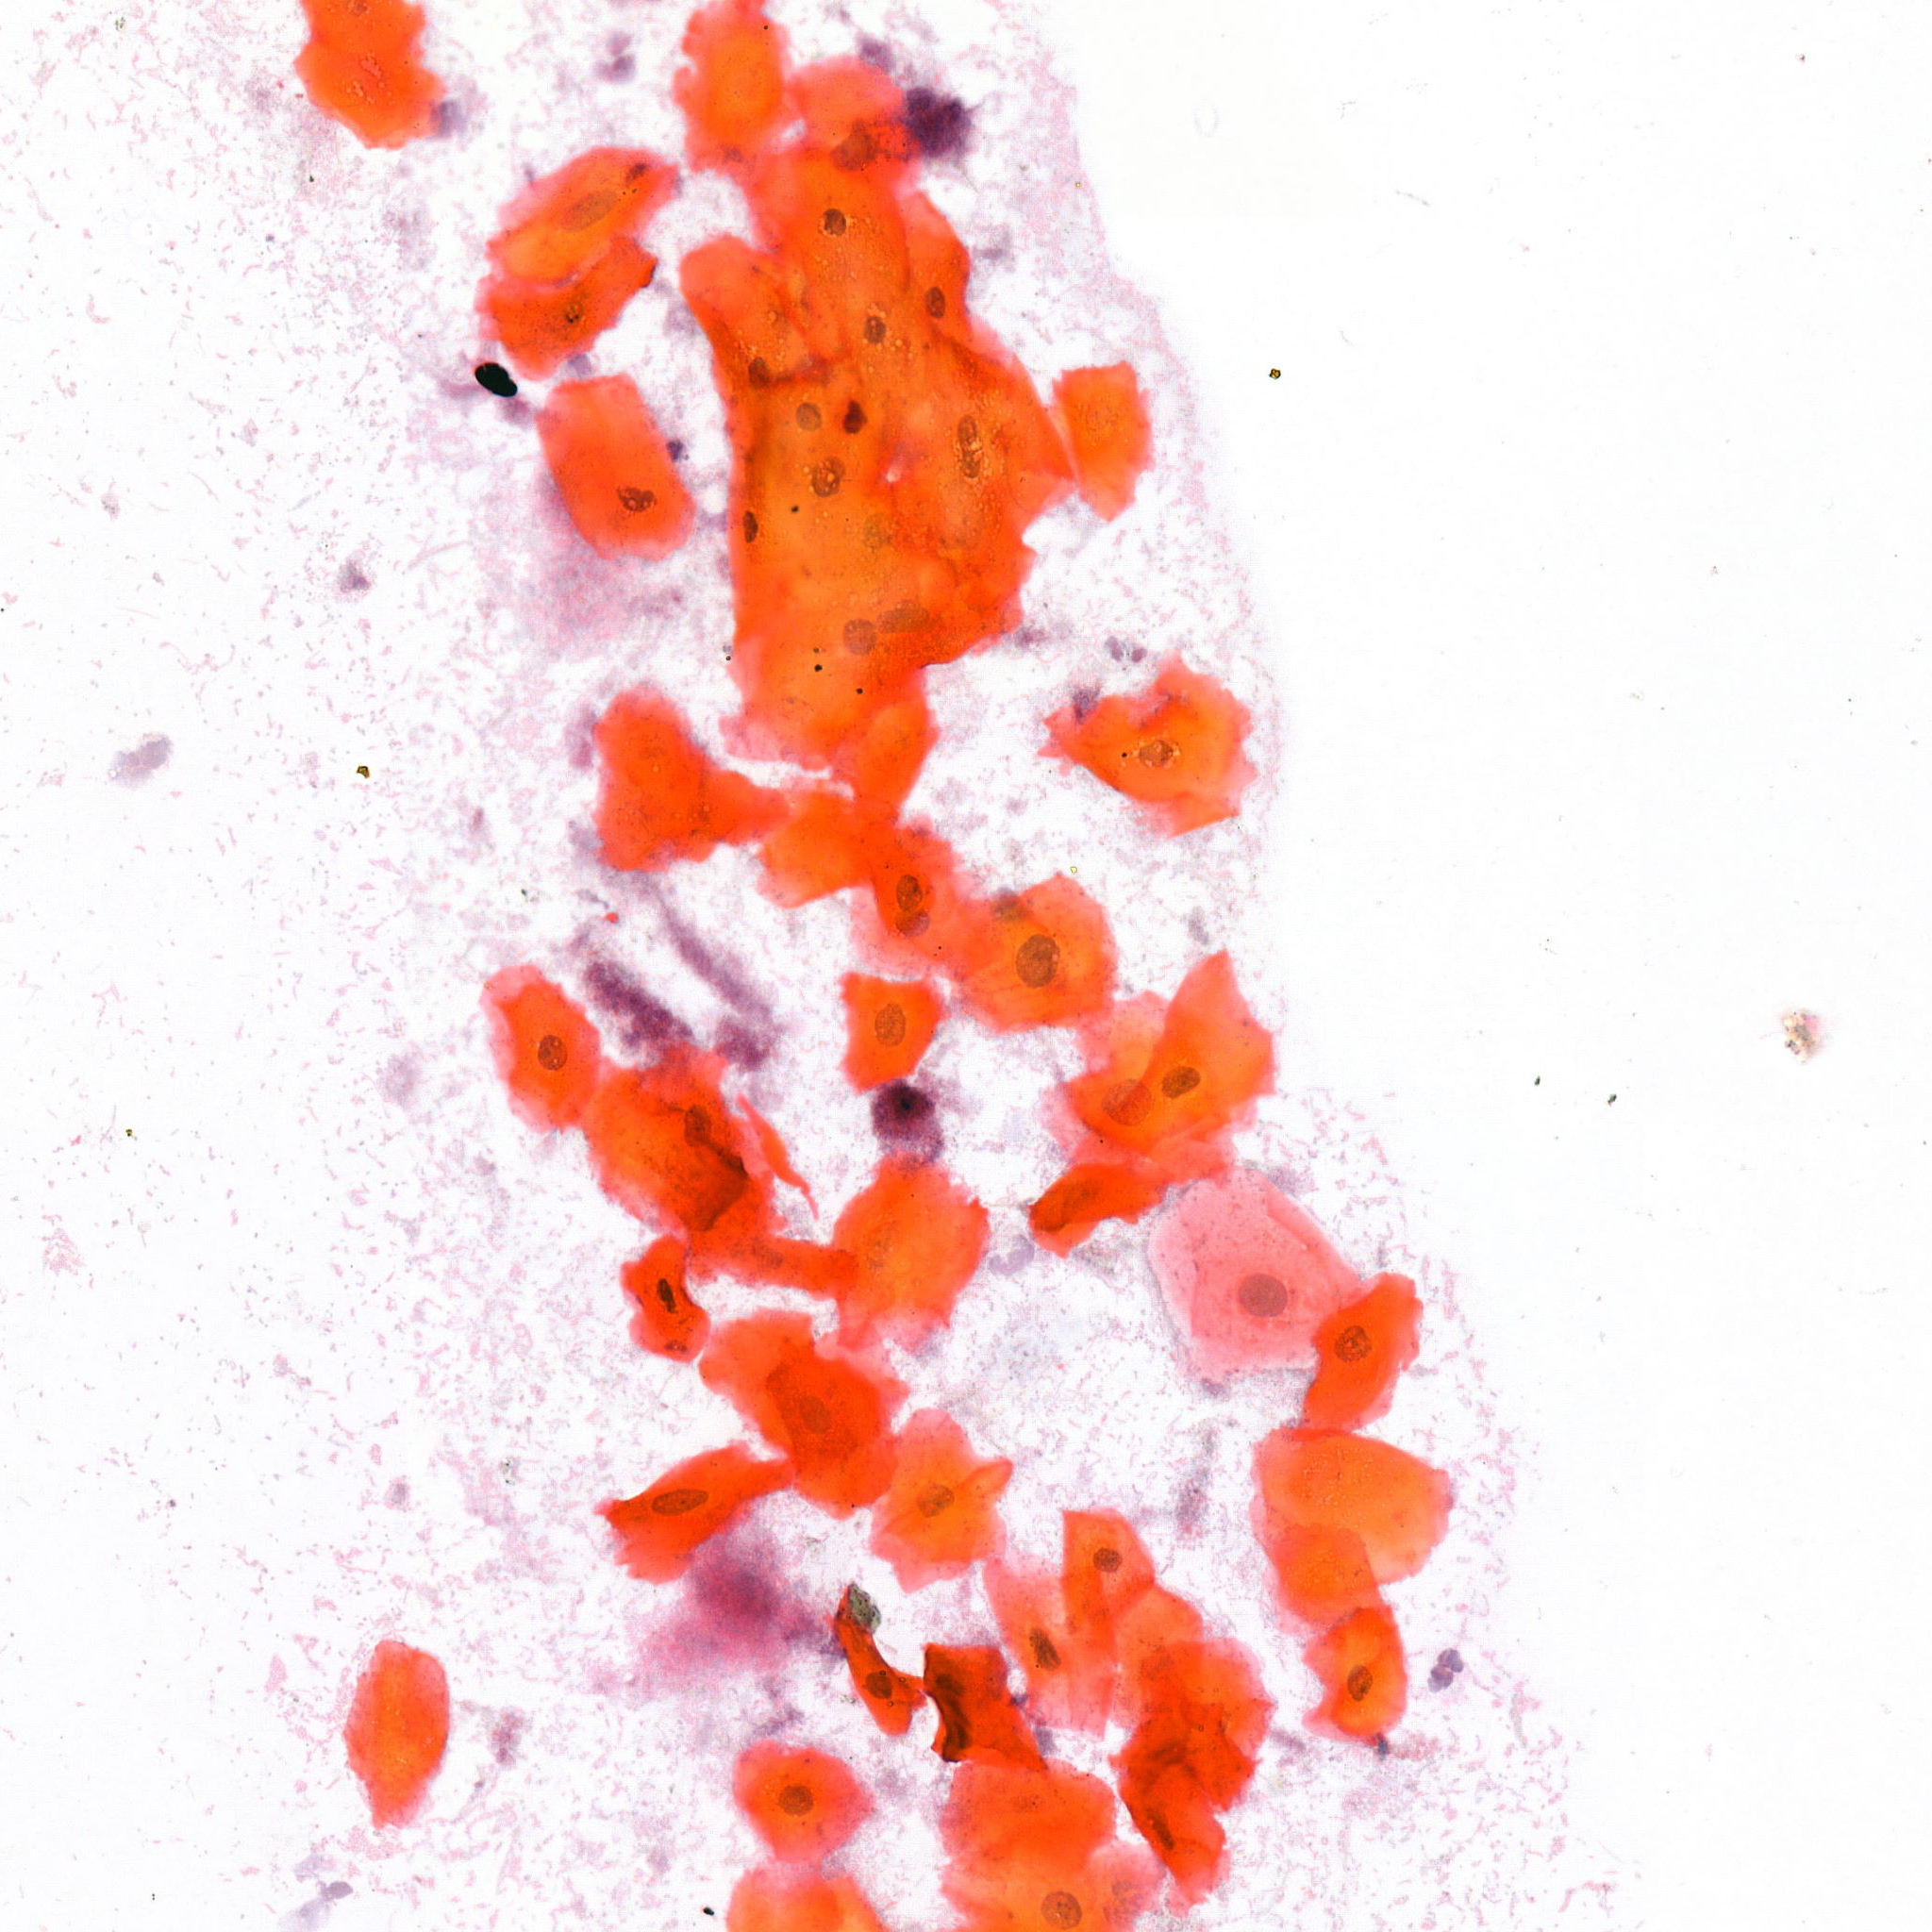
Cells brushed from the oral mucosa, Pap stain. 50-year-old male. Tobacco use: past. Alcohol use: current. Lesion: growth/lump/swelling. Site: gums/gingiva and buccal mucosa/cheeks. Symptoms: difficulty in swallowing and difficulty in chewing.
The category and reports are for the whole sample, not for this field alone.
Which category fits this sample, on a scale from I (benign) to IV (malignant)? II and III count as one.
Category I: normal or benign squamous epithelial cells, no cytological atypia.
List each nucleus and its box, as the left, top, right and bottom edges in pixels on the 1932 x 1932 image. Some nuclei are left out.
Nuclei: left=833, top=122, right=874, bottom=170; left=562, top=190, right=618, bottom=228; left=821, top=208, right=846, bottom=235; left=925, top=287, right=946, bottom=318; left=865, top=319, right=886, bottom=342; left=749, top=358, right=772, bottom=389; left=797, top=403, right=823, bottom=430; left=843, top=403, right=865, bottom=434; left=958, top=416, right=979, bottom=477; left=808, top=454, right=848, bottom=497; left=616, top=484, right=658, bottom=511; left=742, top=511, right=757, bottom=542; left=864, top=513, right=895, bottom=547; left=876, top=599, right=934, bottom=634; left=844, top=617, right=875, bottom=653; left=1136, top=738, right=1177, bottom=772; left=896, top=877, right=921, bottom=908; left=896, top=909, right=927, bottom=934; left=1015, top=935, right=1059, bottom=987; left=874, top=1003, right=908, bottom=1047; left=536, top=1035, right=569, bottom=1071; left=1160, top=1068, right=1201, bottom=1096; left=1103, top=1079, right=1151, bottom=1124; left=684, top=1105, right=710, bottom=1147; left=1239, top=1273, right=1289, bottom=1320; left=1333, top=1326, right=1369, bottom=1361; left=795, top=1393, right=833, bottom=1436; left=919, top=1483, right=956, bottom=1517; left=652, top=1488, right=708, bottom=1515; left=1092, top=1549, right=1124, bottom=1571; left=1031, top=1630, right=1059, bottom=1669; left=1348, top=1666, right=1372, bottom=1700; left=865, top=1672, right=893, bottom=1698; left=780, top=1784, right=814, bottom=1816; left=1041, top=1890, right=1082, bottom=1930
Patient's initial cytology report: Focal dense lymphocytic infiltrate with fibrosis.
Review of this slide: Normal, cluster.